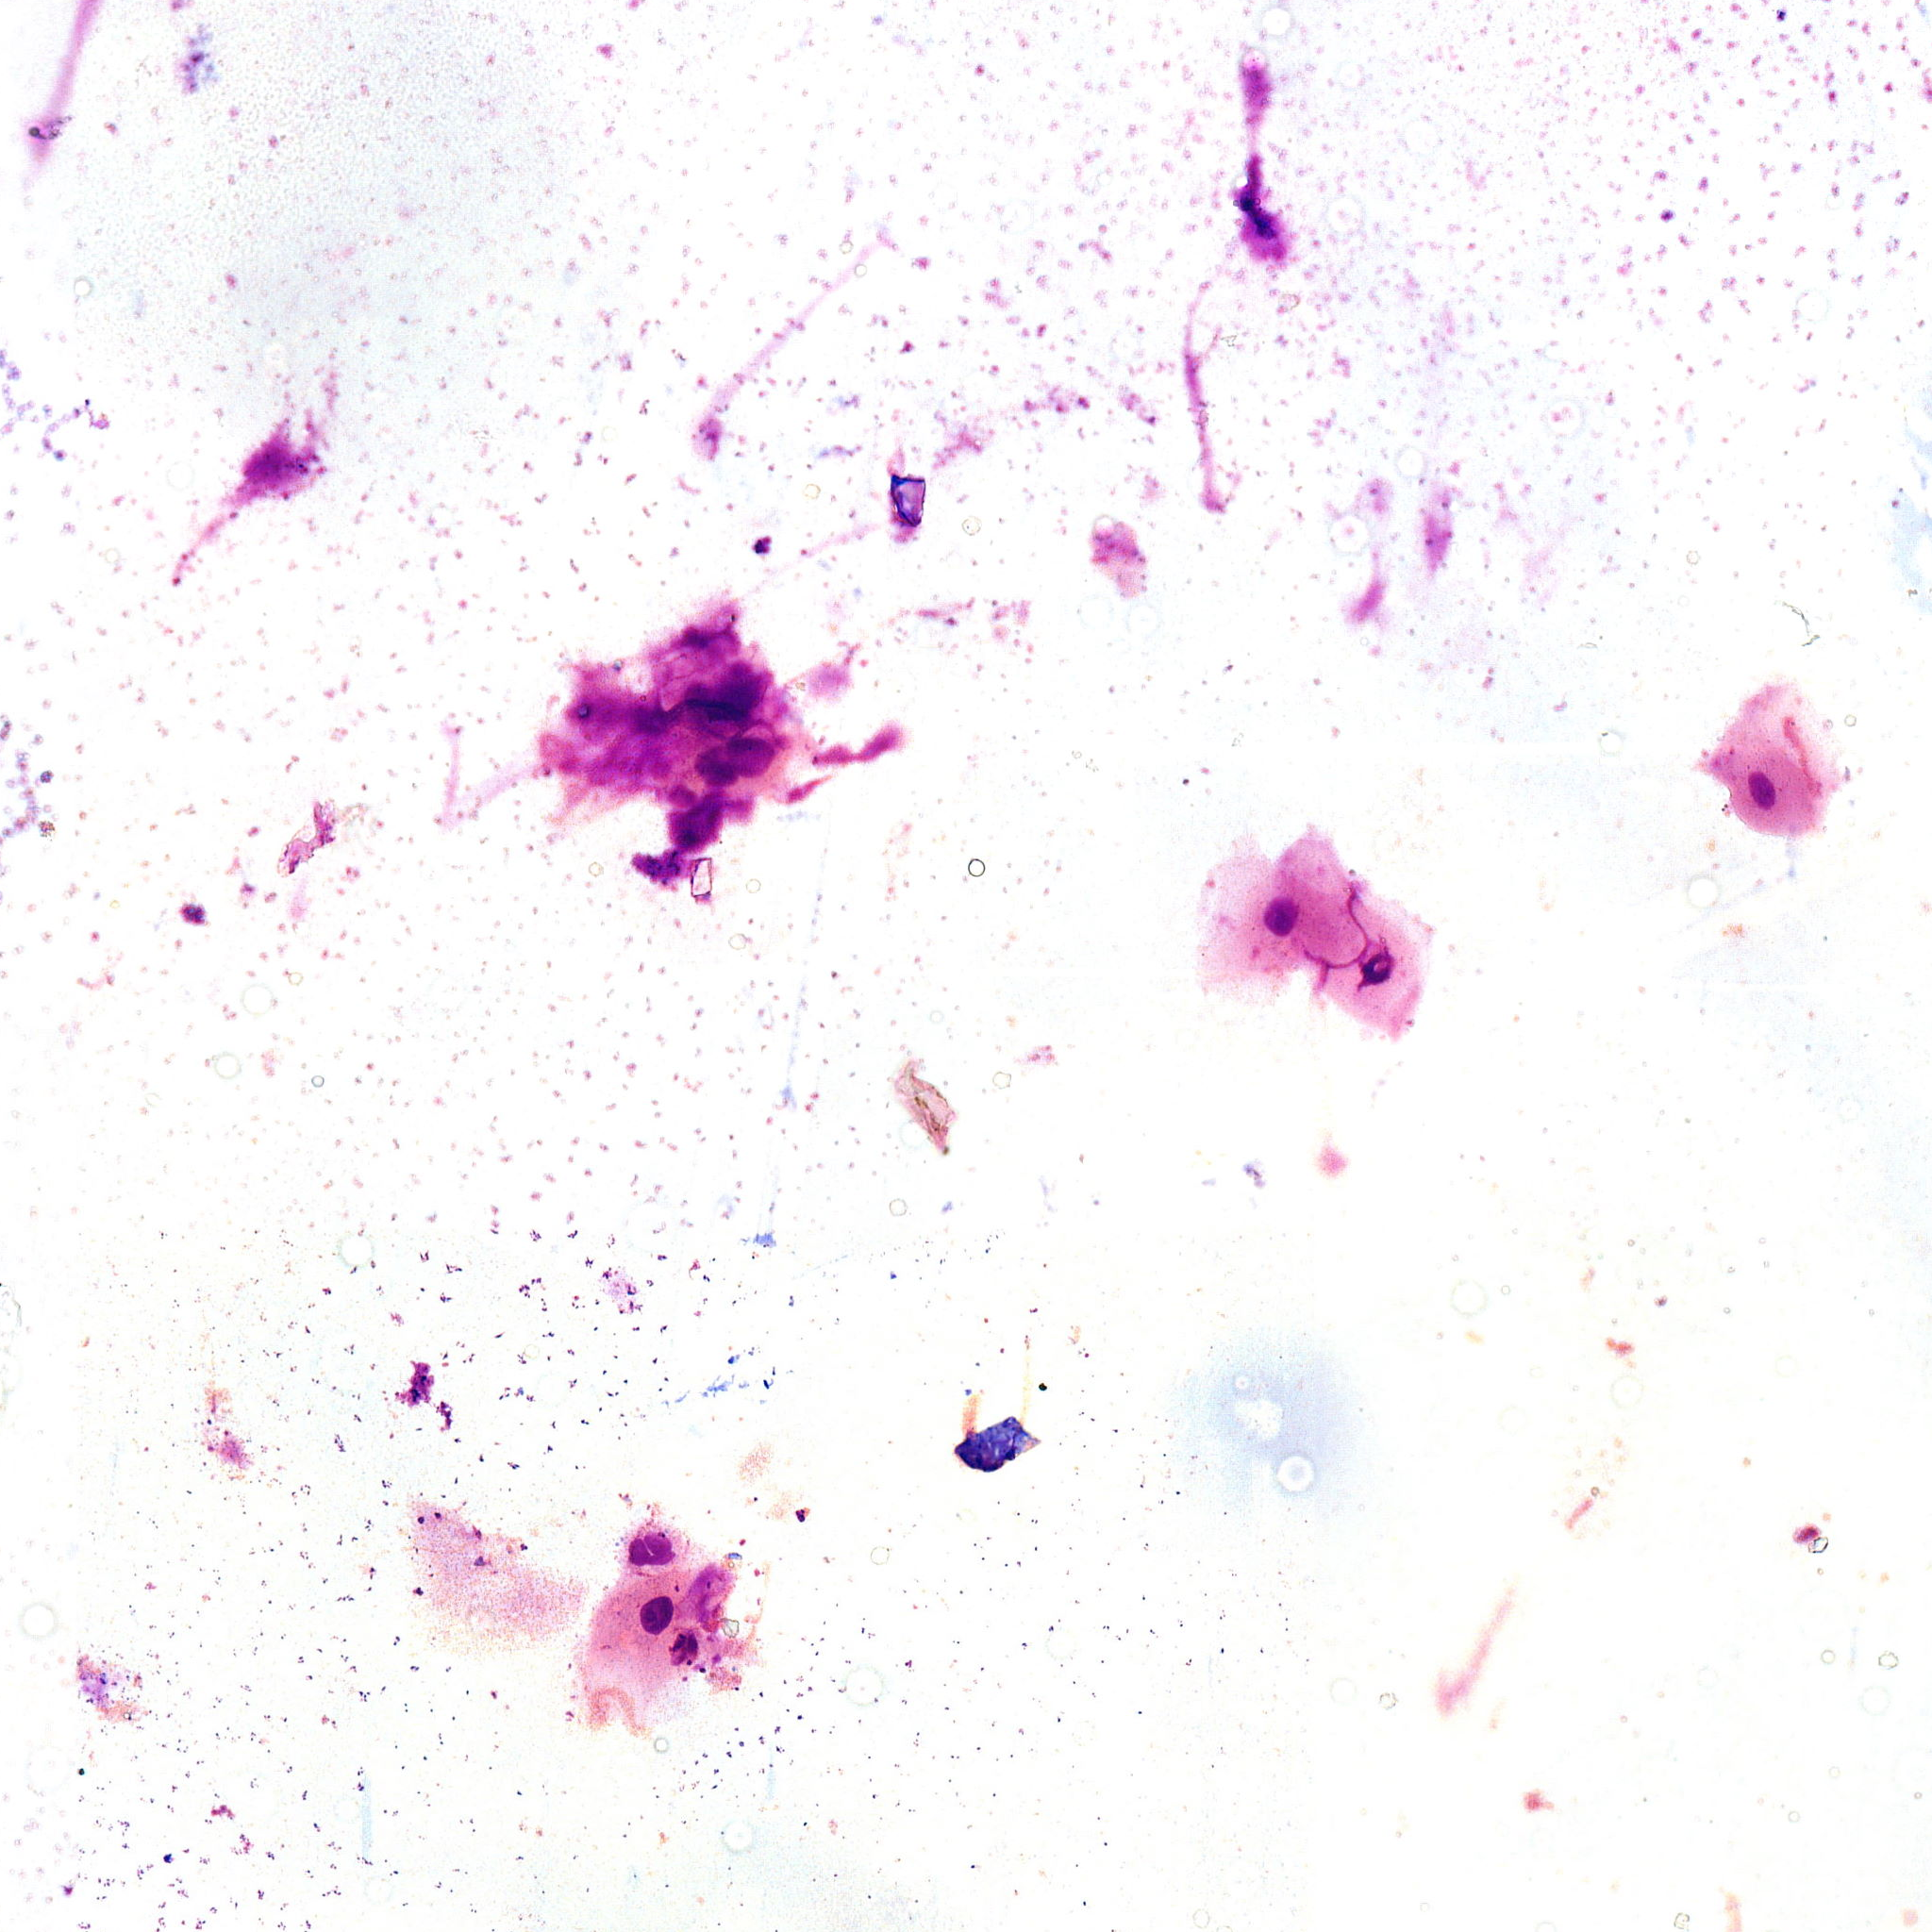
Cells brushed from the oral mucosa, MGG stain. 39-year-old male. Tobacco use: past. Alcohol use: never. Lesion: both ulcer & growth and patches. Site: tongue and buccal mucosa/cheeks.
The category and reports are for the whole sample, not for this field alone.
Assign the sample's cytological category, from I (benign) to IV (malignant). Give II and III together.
Category IV: malignant cells.
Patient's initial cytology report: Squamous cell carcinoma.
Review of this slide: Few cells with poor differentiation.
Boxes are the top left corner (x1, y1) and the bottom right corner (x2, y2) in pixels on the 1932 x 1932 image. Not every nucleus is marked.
Nuclei: x1=1747, y1=771, x2=1774, y2=809; x1=1262, y1=895, x2=1298, y2=937; x1=1363, y1=953, x2=1396, y2=983; x1=640, y1=1596, x2=673, y2=1634